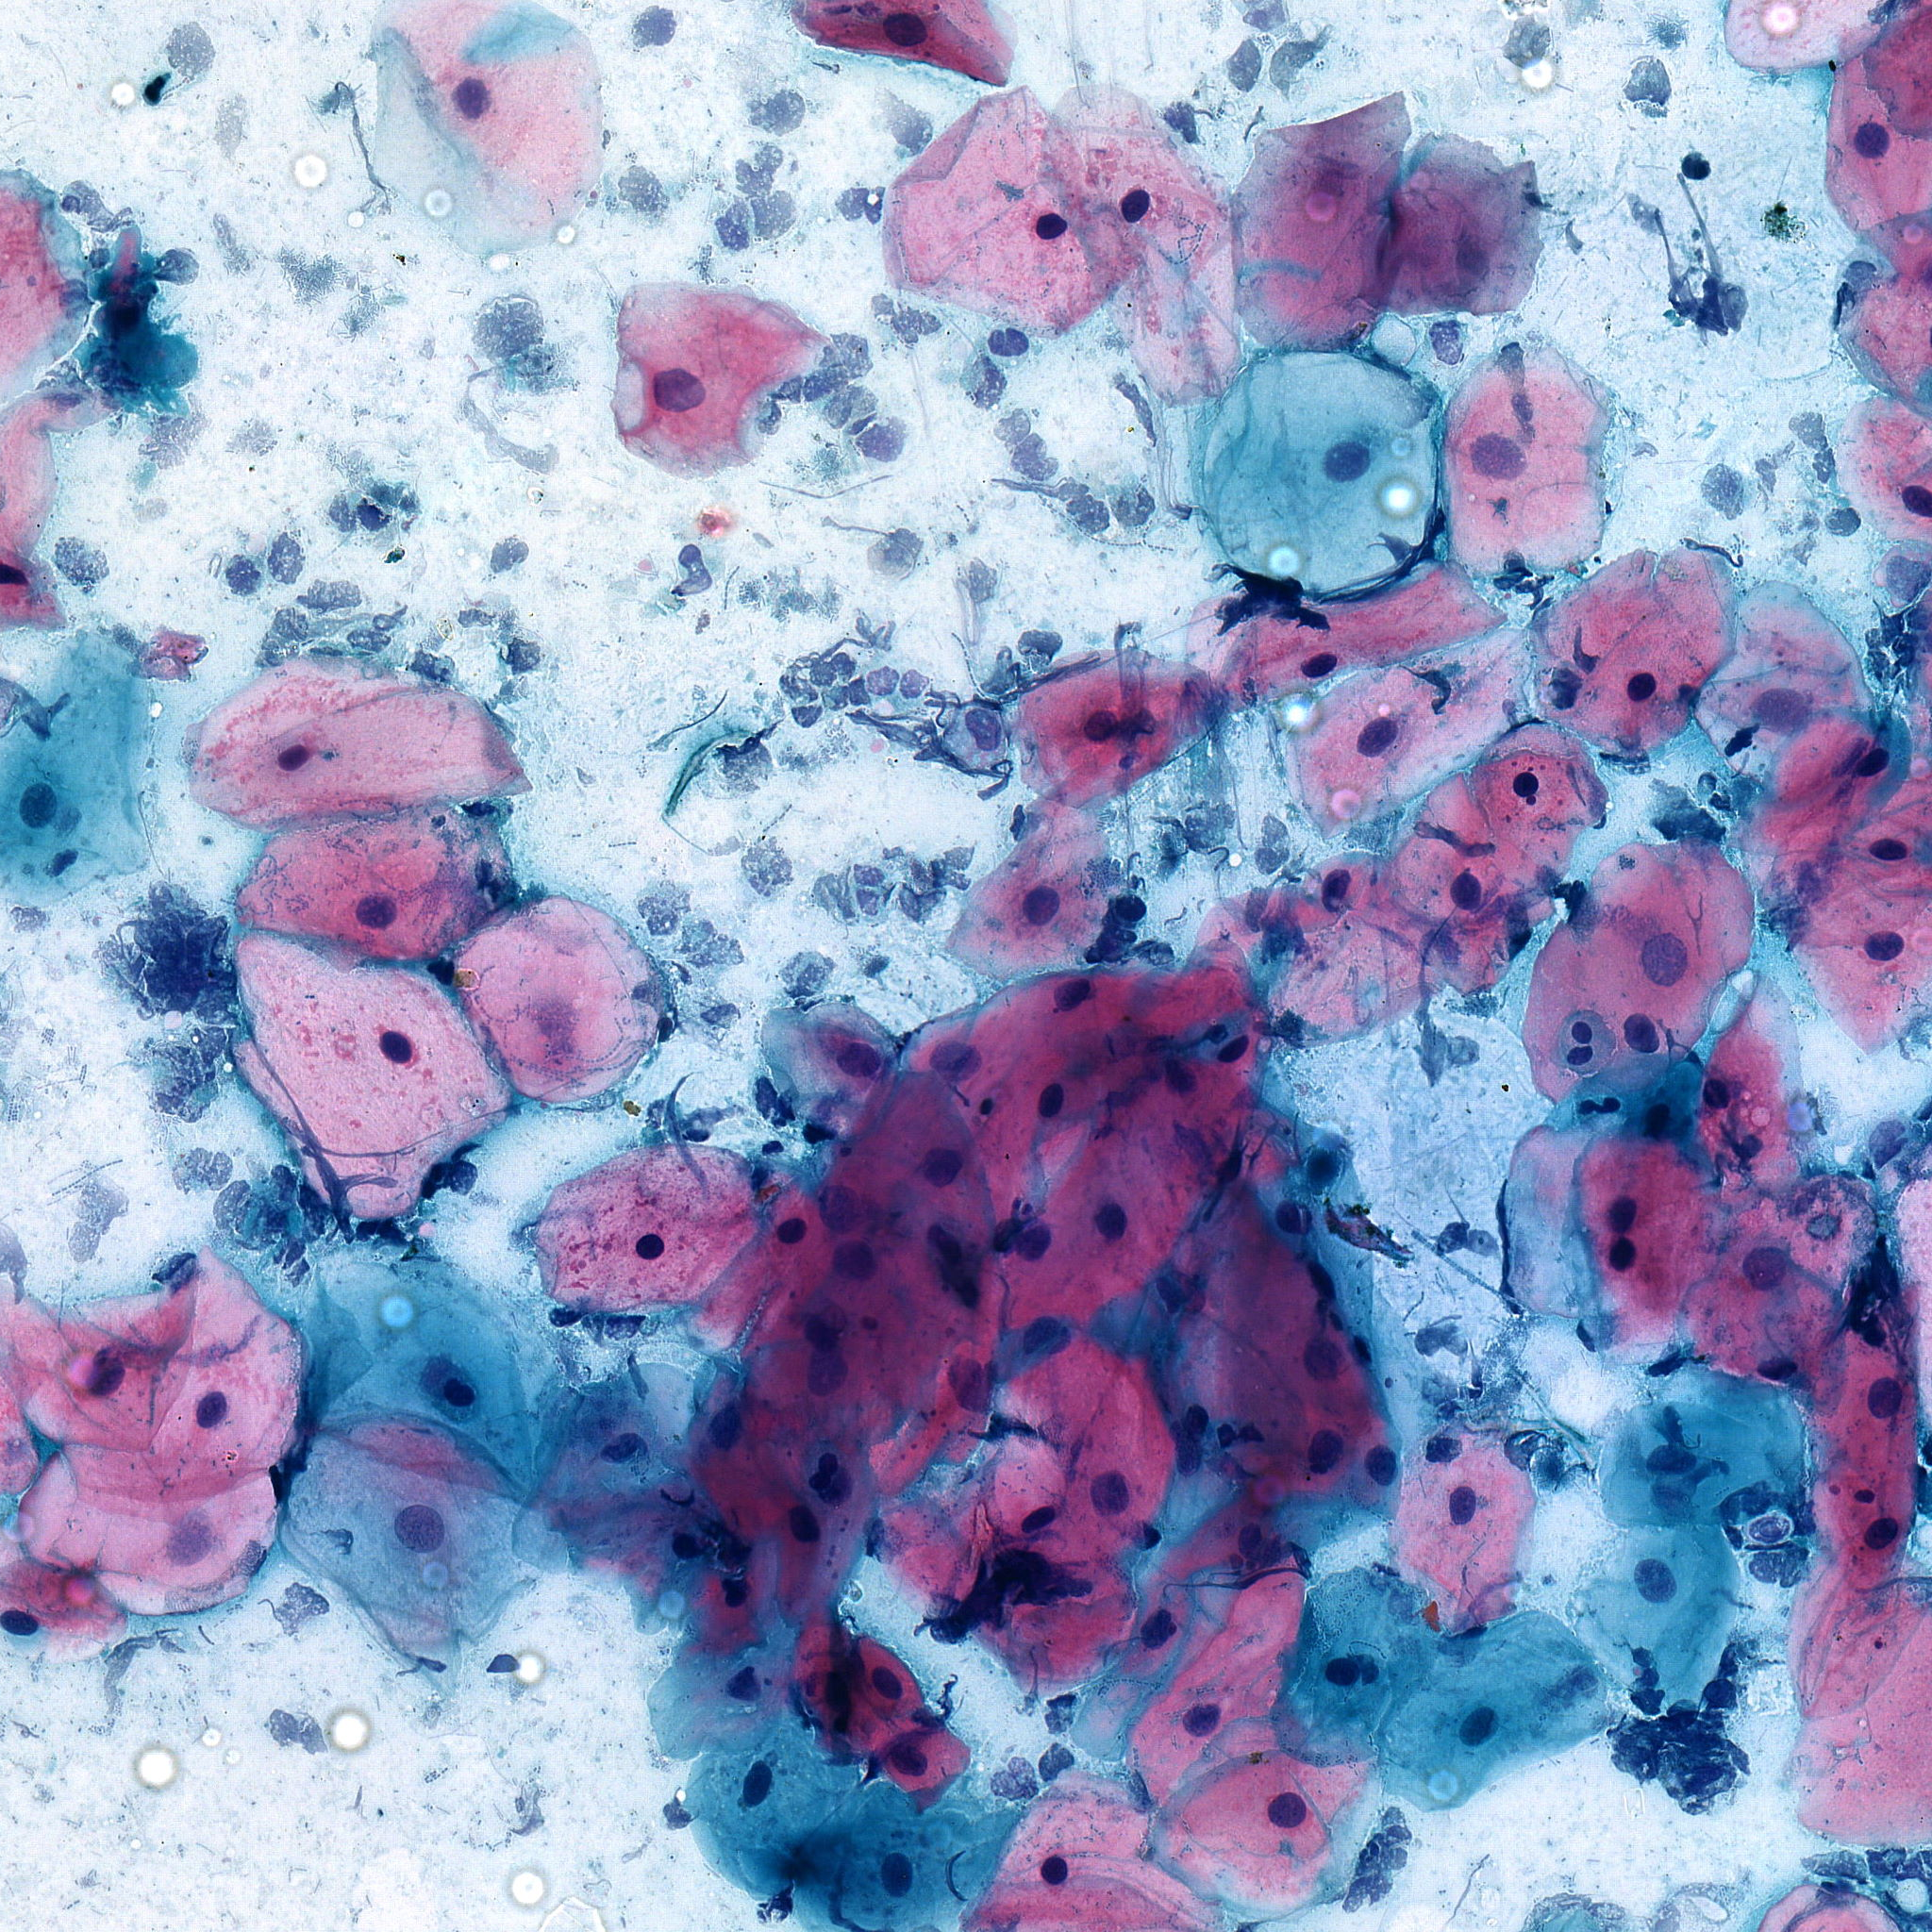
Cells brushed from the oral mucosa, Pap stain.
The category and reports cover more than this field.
Sample category II or III (scale I to IV): changes from mild to suspicious, short of a definite malignant diagnosis.
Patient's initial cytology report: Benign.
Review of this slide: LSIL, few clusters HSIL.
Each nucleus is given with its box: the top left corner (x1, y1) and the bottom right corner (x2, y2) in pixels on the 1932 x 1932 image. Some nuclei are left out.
Nuclei: x1=883, y1=12, x2=926, y2=46; x1=452, y1=78, x2=490, y2=118; x1=1854, y1=122, x2=1889, y2=158; x1=1123, y1=190, x2=1151, y2=223; x1=1036, y1=213, x2=1068, y2=241; x1=653, y1=368, x2=705, y2=411; x1=1471, y1=433, x2=1525, y2=478; x1=1324, y1=441, x2=1370, y2=481; x1=1901, y1=485, x2=1931, y2=517; x1=1301, y1=653, x2=1337, y2=677; x1=1626, y1=673, x2=1656, y2=701; x1=1752, y1=688, x2=1812, y2=733; x1=1085, y1=709, x2=1116, y2=744; x1=1357, y1=716, x2=1397, y2=757; x1=277, y1=744, x2=309, y2=771; x1=1856, y1=747, x2=1888, y2=776; x1=1513, y1=772, x2=1538, y2=797; x1=1869, y1=837, x2=1907, y2=860; x1=1450, y1=869, x2=1481, y2=909; x1=1321, y1=869, x2=1350, y2=911; x1=1024, y1=886, x2=1059, y2=927; x1=356, y1=895, x2=396, y2=928; x1=1864, y1=931, x2=1904, y2=960; x1=1641, y1=933, x2=1689, y2=985; x1=1054, y1=977, x2=1091, y2=1010; x1=1624, y1=1013, x2=1658, y2=1052; x1=379, y1=1030, x2=412, y2=1063; x1=837, y1=1041, x2=881, y2=1076; x1=931, y1=1041, x2=980, y2=1084; x1=1165, y1=1058, x2=1195, y2=1092; x1=1038, y1=1083, x2=1063, y2=1117; x1=1643, y1=1103, x2=1670, y2=1138; x1=922, y1=1149, x2=961, y2=1186; x1=818, y1=1185, x2=864, y2=1231; x1=1608, y1=1197, x2=1636, y2=1233; x1=1094, y1=1203, x2=1126, y2=1240; x1=636, y1=1233, x2=663, y2=1259; x1=1608, y1=1237, x2=1635, y2=1270; x1=834, y1=1241, x2=874, y2=1278; x1=1742, y1=1247, x2=1788, y2=1290; x1=1023, y1=1316, x2=1070, y2=1356; x1=1304, y1=1335, x2=1341, y2=1378; x1=808, y1=1350, x2=847, y2=1396; x1=86, y1=1357, x2=125, y2=1395; x1=442, y1=1377, x2=475, y2=1407; x1=1868, y1=1377, x2=1903, y2=1418; x1=196, y1=1391, x2=227, y2=1427; x1=709, y1=1404, x2=741, y2=1450; x1=600, y1=1433, x2=646, y2=1462; x1=1307, y1=1430, x2=1342, y2=1473; x1=1646, y1=1443, x2=1696, y2=1474; x1=1365, y1=1445, x2=1396, y2=1485; x1=1091, y1=1472, x2=1128, y2=1514; x1=1449, y1=1486, x2=1476, y2=1524; x1=1022, y1=1506, x2=1055, y2=1532; x1=790, y1=1507, x2=821, y2=1541; x1=394, y1=1505, x2=444, y2=1552; x1=1864, y1=1517, x2=1898, y2=1549; x1=166, y1=1508, x2=216, y2=1565; x1=1239, y1=1524, x2=1261, y2=1557; x1=1636, y1=1559, x2=1675, y2=1602; x1=0, y1=1610, x2=38, y2=1634; x1=1141, y1=1608, x2=1175, y2=1648; x1=1355, y1=1655, x2=1378, y2=1684; x1=1324, y1=1657, x2=1358, y2=1685; x1=873, y1=1668, x2=902, y2=1699; x1=824, y1=1673, x2=850, y2=1712; x1=1182, y1=1704, x2=1220, y2=1736; x1=1458, y1=1707, x2=1496, y2=1745; x1=892, y1=1744, x2=927, y2=1775; x1=743, y1=1761, x2=772, y2=1807; x1=1267, y1=1791, x2=1306, y2=1827; x1=1041, y1=1856, x2=1067, y2=1884; x1=883, y1=1854, x2=911, y2=1897